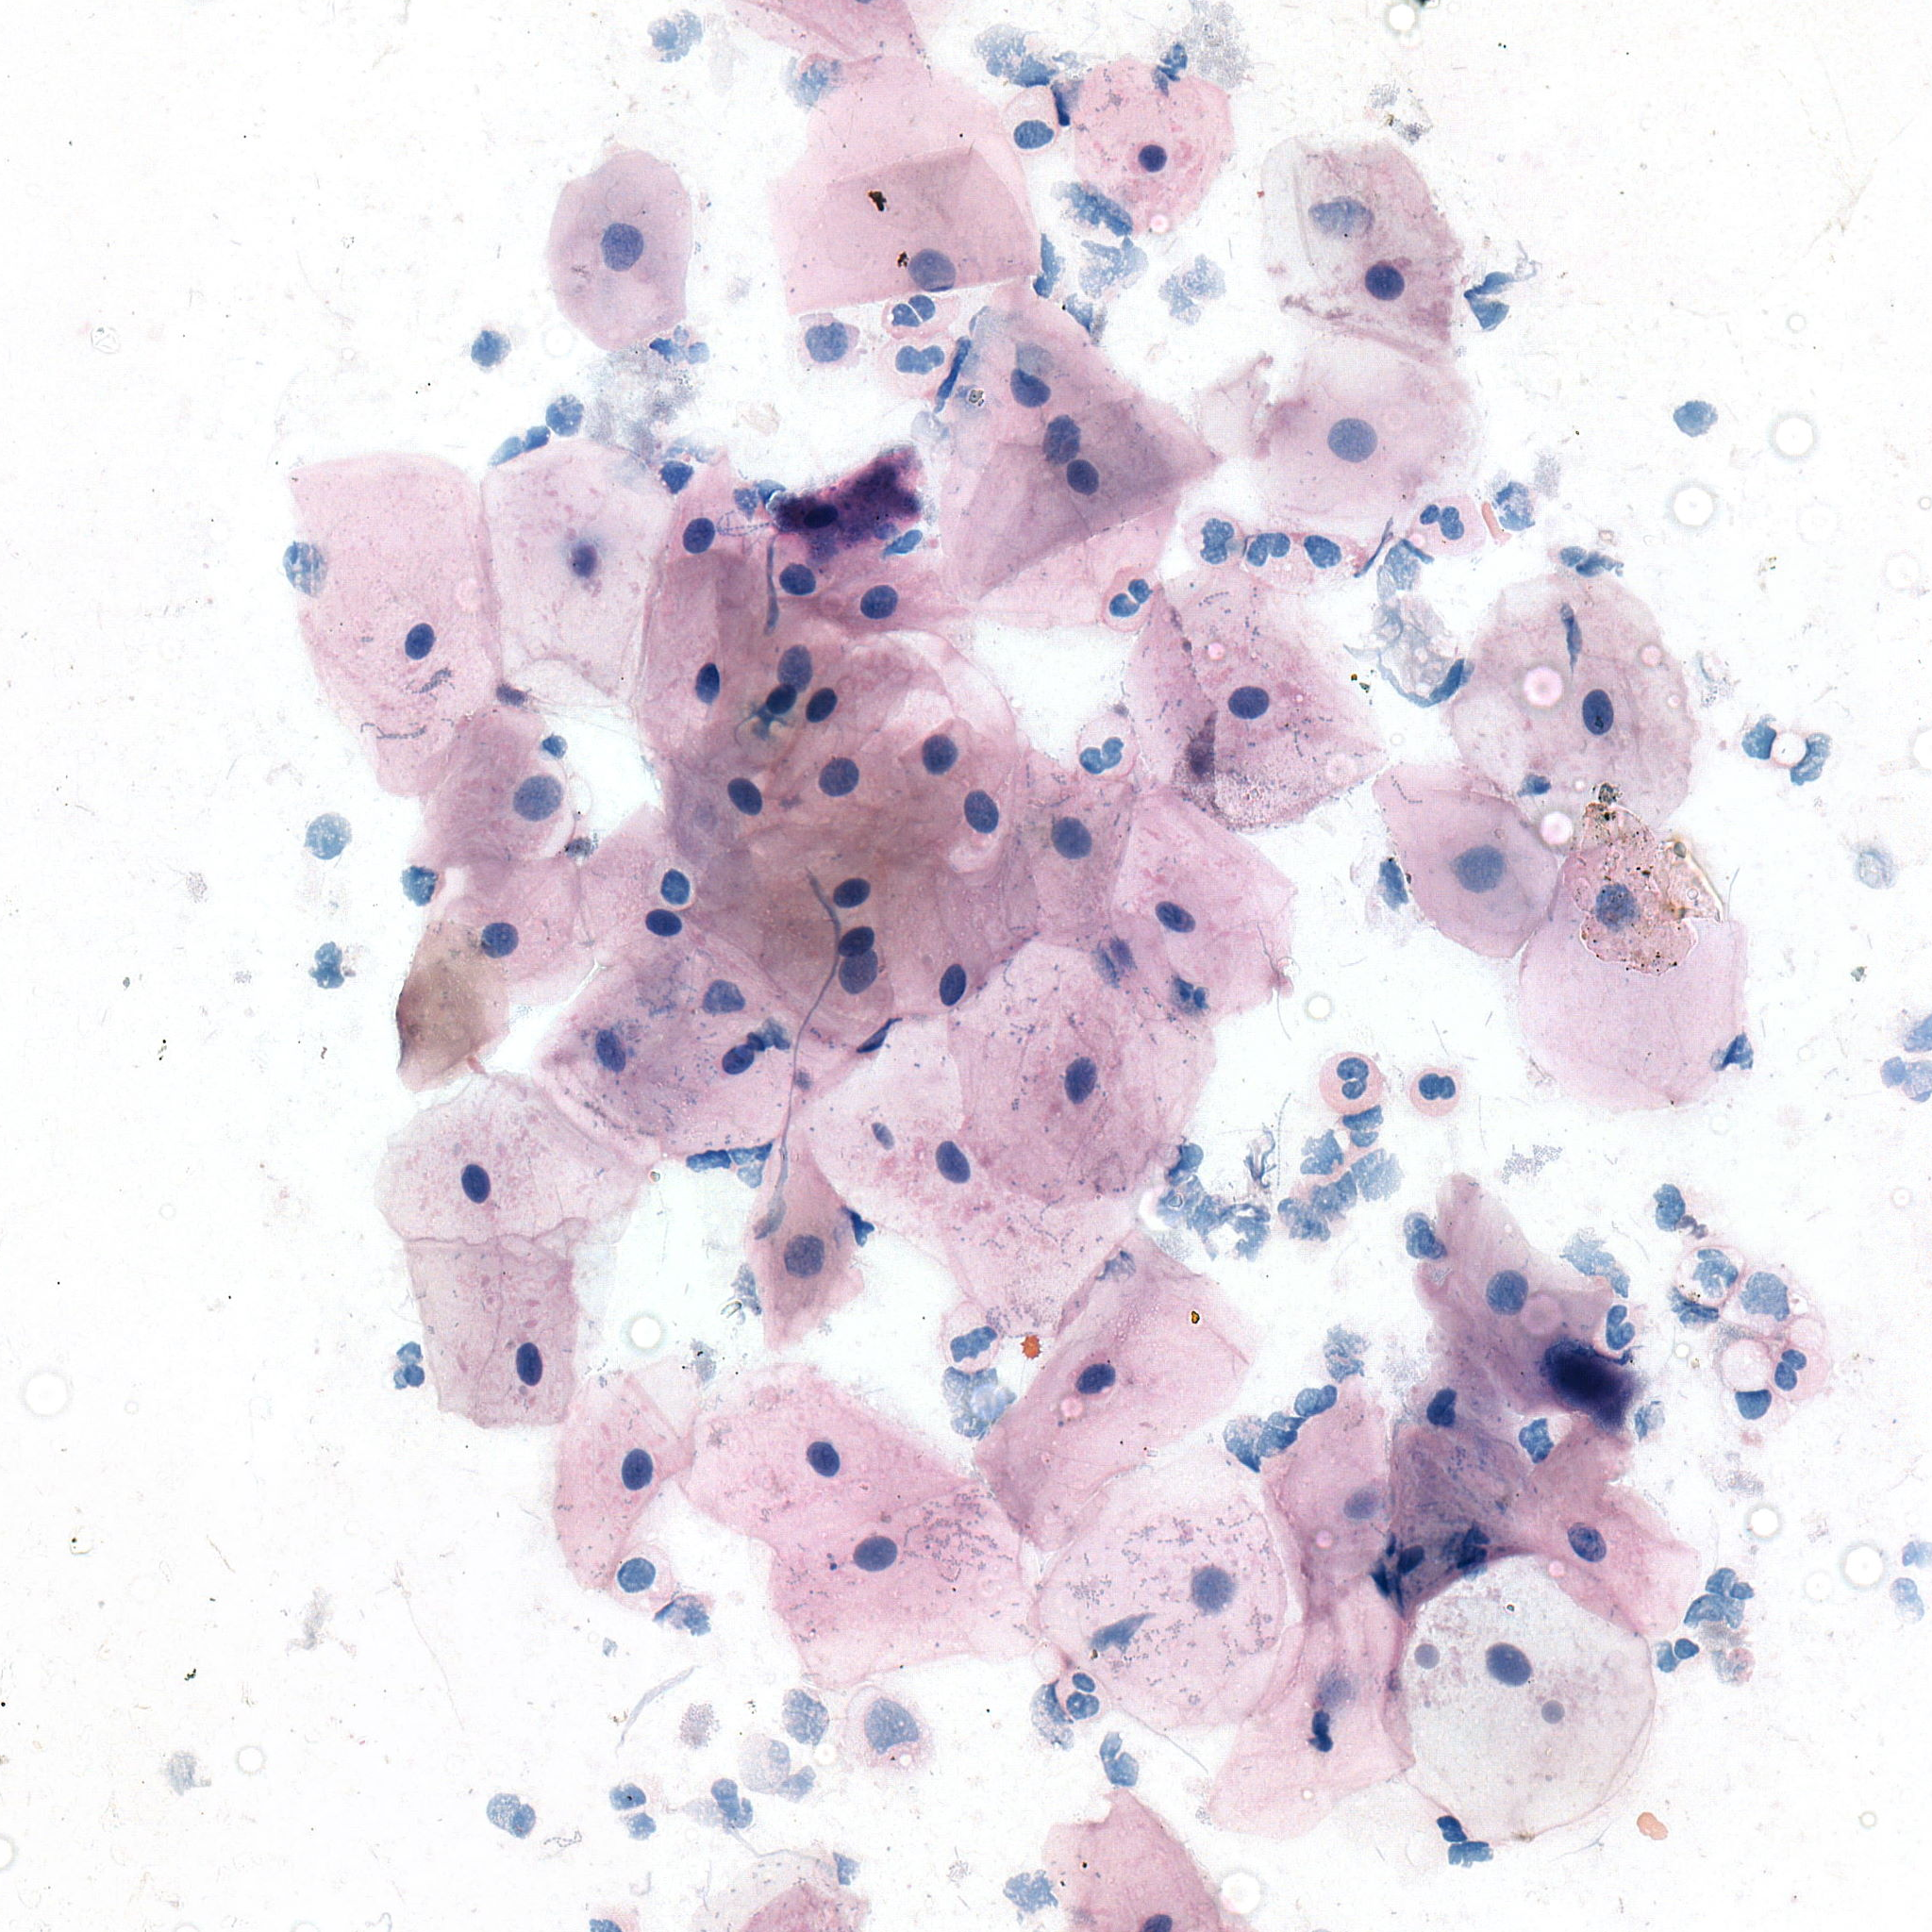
Brush smear from the mouth, Pap stain.
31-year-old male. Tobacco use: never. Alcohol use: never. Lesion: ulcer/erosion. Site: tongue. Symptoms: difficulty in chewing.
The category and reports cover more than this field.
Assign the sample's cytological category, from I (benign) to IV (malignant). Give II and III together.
Category II or III: changes from mild to suspicious, short of a definite malignant diagnosis.
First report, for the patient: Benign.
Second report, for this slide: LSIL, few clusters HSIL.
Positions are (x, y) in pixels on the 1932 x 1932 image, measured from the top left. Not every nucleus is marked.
Nuclei: (1033, 134); (1152, 158); (623, 248); (932, 270); (1384, 281); (1030, 387); (1061, 439); (1352, 440); (1082, 477); (699, 535); (1323, 550); (583, 559); (797, 579); (879, 601); (420, 641); (708, 683); (782, 700); (1249, 702); (821, 705); (1598, 712); (940, 754); (839, 777); (744, 796); (538, 798); (983, 811); (1071, 838); (1478, 869); (675, 887); (851, 893); (1616, 907); (1175, 916); (663, 923); (499, 940); (856, 941); (860, 972); (952, 984); (723, 996); (610, 1050); (737, 1059); (1081, 1080); (950, 1161); (475, 1183); (804, 1256); (1507, 1291); (529, 1364); (1095, 1378); (823, 1459); (637, 1469); (1362, 1502); (875, 1553); (636, 1575); (1213, 1590); (1508, 1664); (1156, 1922)